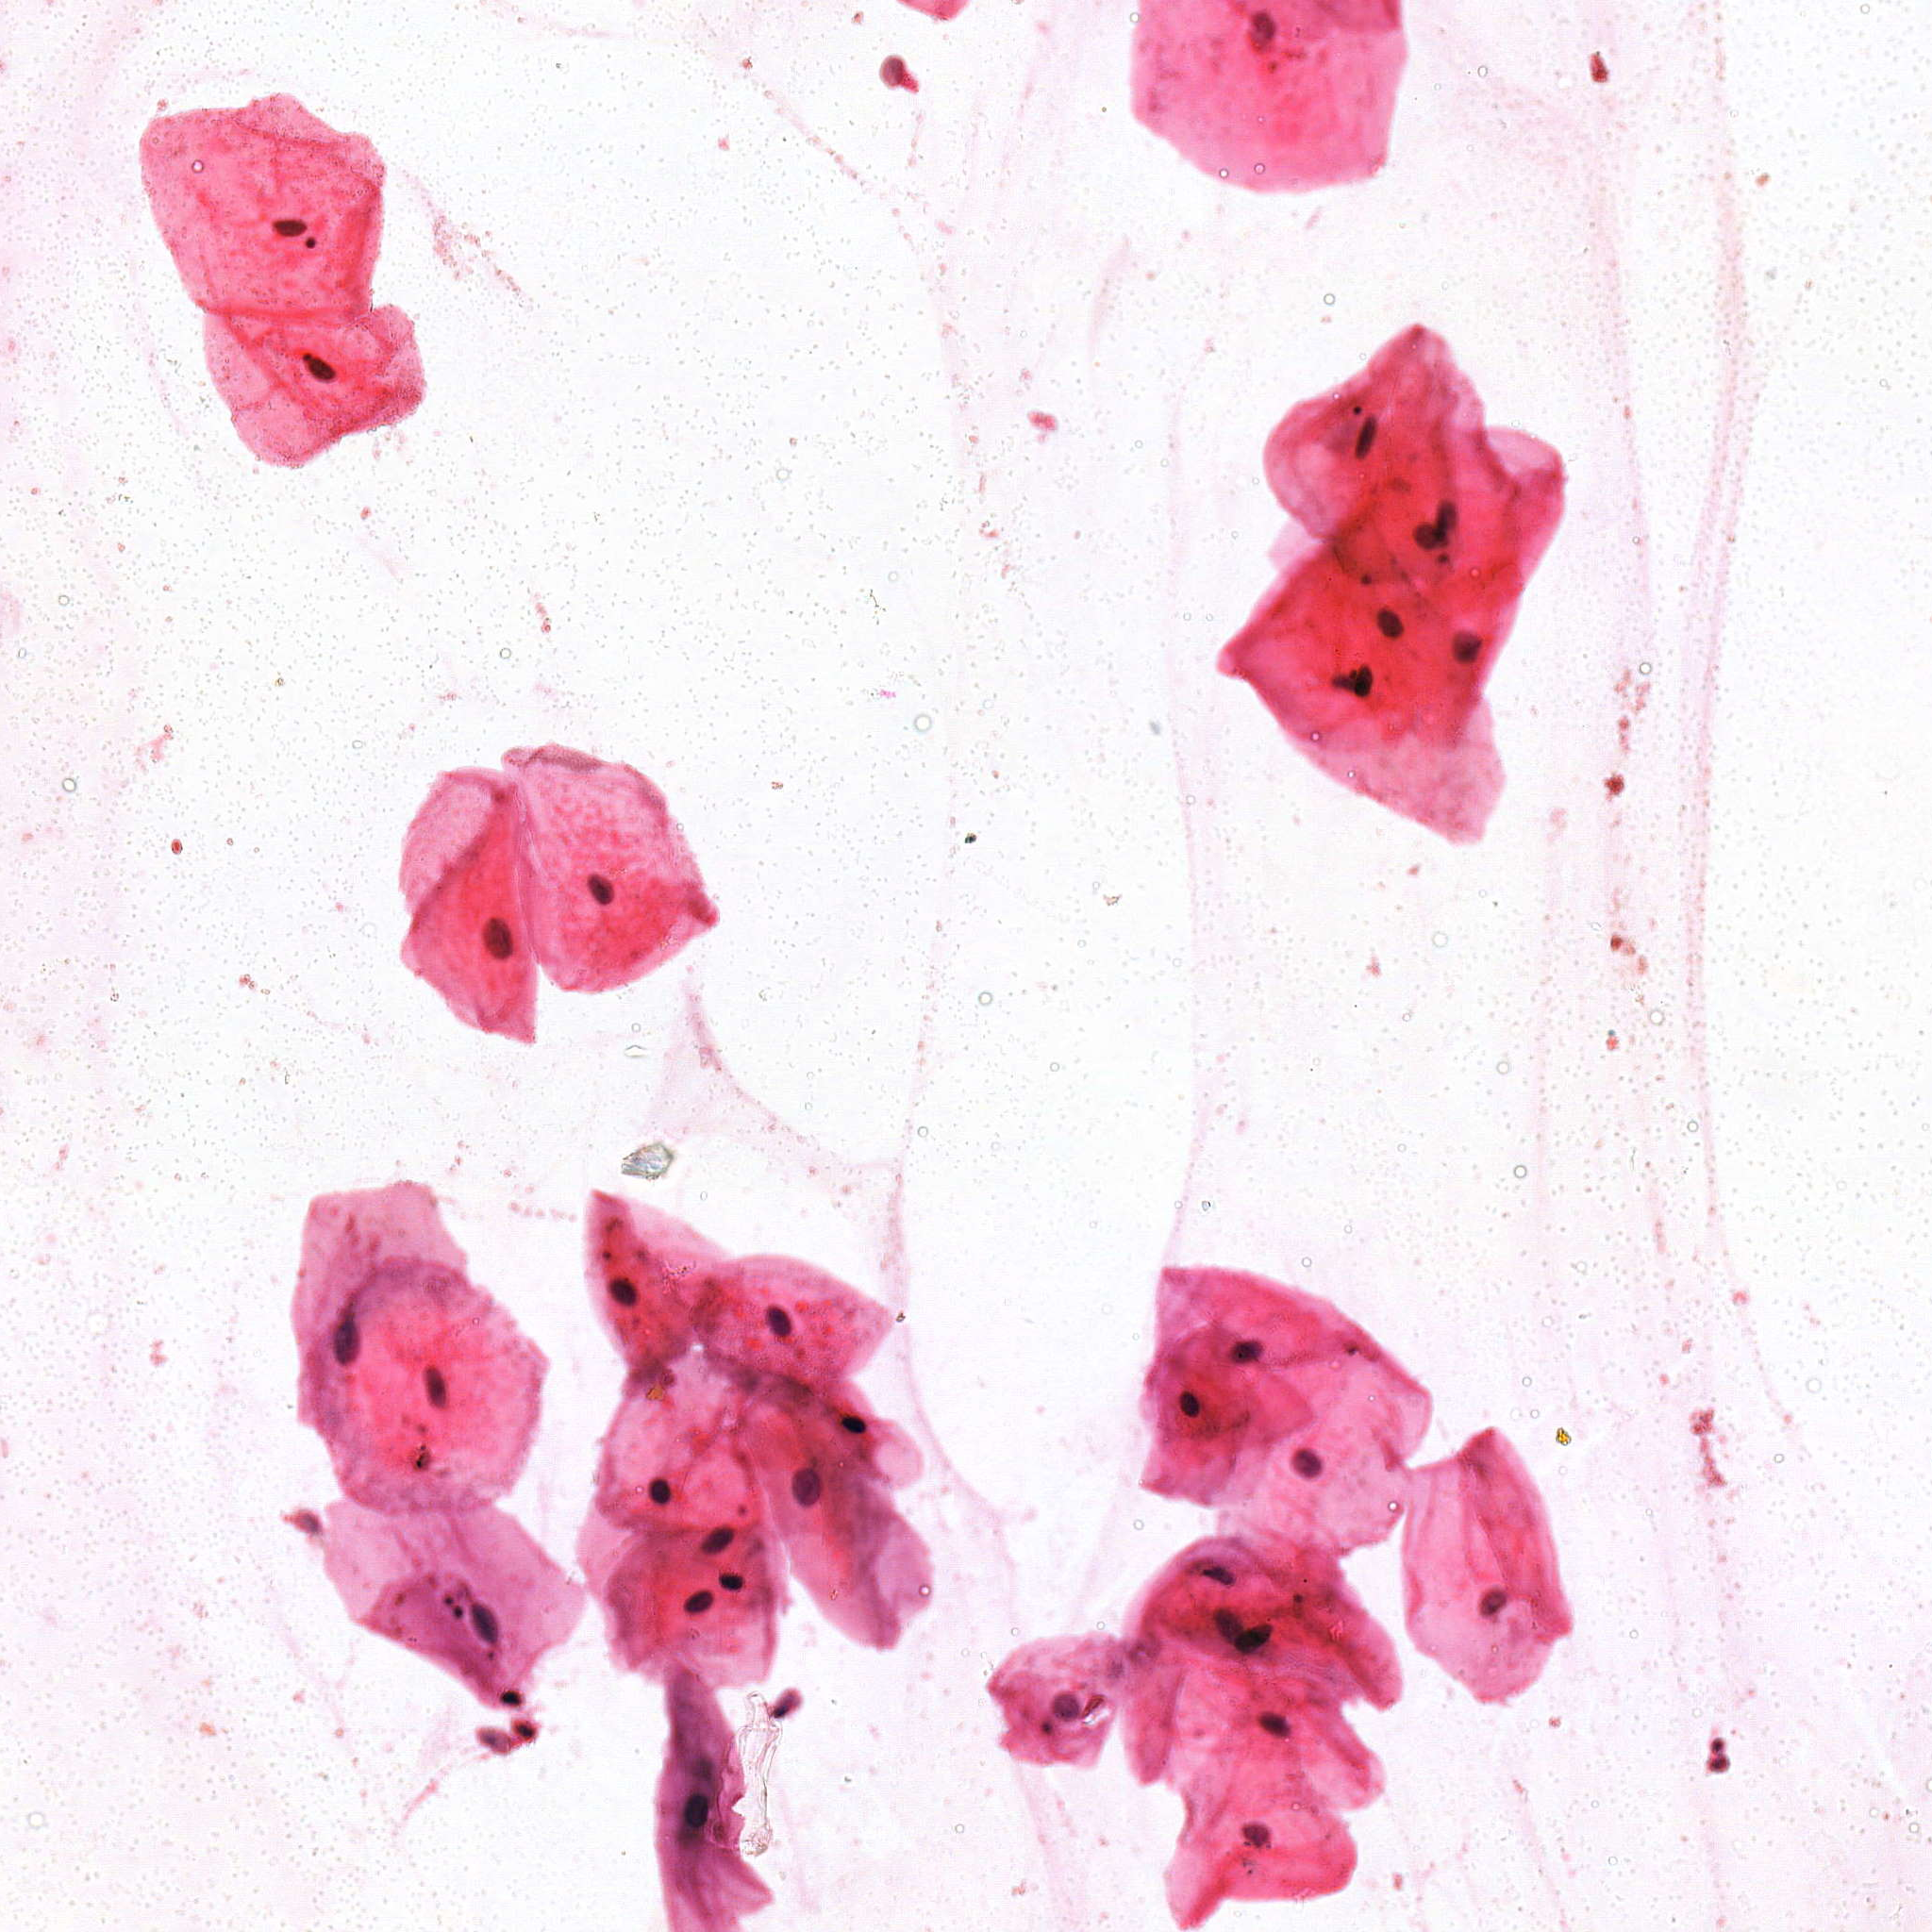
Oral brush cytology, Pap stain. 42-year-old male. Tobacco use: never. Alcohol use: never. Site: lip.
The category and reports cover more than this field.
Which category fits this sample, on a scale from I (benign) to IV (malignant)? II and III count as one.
Category I: benign squamous cells without atypia.
Patient's initial cytology report: Normal.
Review of this slide: NILM.
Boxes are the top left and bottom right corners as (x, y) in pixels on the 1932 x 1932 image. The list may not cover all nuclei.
Nuclei: (1250, 14), (1276, 53); (274, 219), (307, 236); (301, 352), (335, 381); (1355, 416), (1376, 458); (1415, 526), (1447, 549); (1377, 609), (1404, 636); (1455, 629), (1481, 661); (588, 874), (614, 903); (484, 920), (513, 958); (608, 1278), (636, 1305); (767, 1307), (791, 1334); (333, 1319), (359, 1365); (1235, 1341), (1261, 1359); (423, 1367), (446, 1407); (1179, 1391), (1199, 1417); (842, 1418), (865, 1433); (1291, 1448), (1322, 1477); (794, 1469), (821, 1505); (649, 1478), (670, 1504); (704, 1527), (734, 1553); (721, 1575), (743, 1590); (687, 1592), (712, 1612); (1478, 1592), (1505, 1614); (468, 1603), (496, 1639); (1215, 1611), (1243, 1642); (1237, 1627), (1270, 1653); (1054, 1696), (1080, 1722); (1260, 1712), (1289, 1736); (685, 1793), (708, 1824); (1243, 1824), (1269, 1843)